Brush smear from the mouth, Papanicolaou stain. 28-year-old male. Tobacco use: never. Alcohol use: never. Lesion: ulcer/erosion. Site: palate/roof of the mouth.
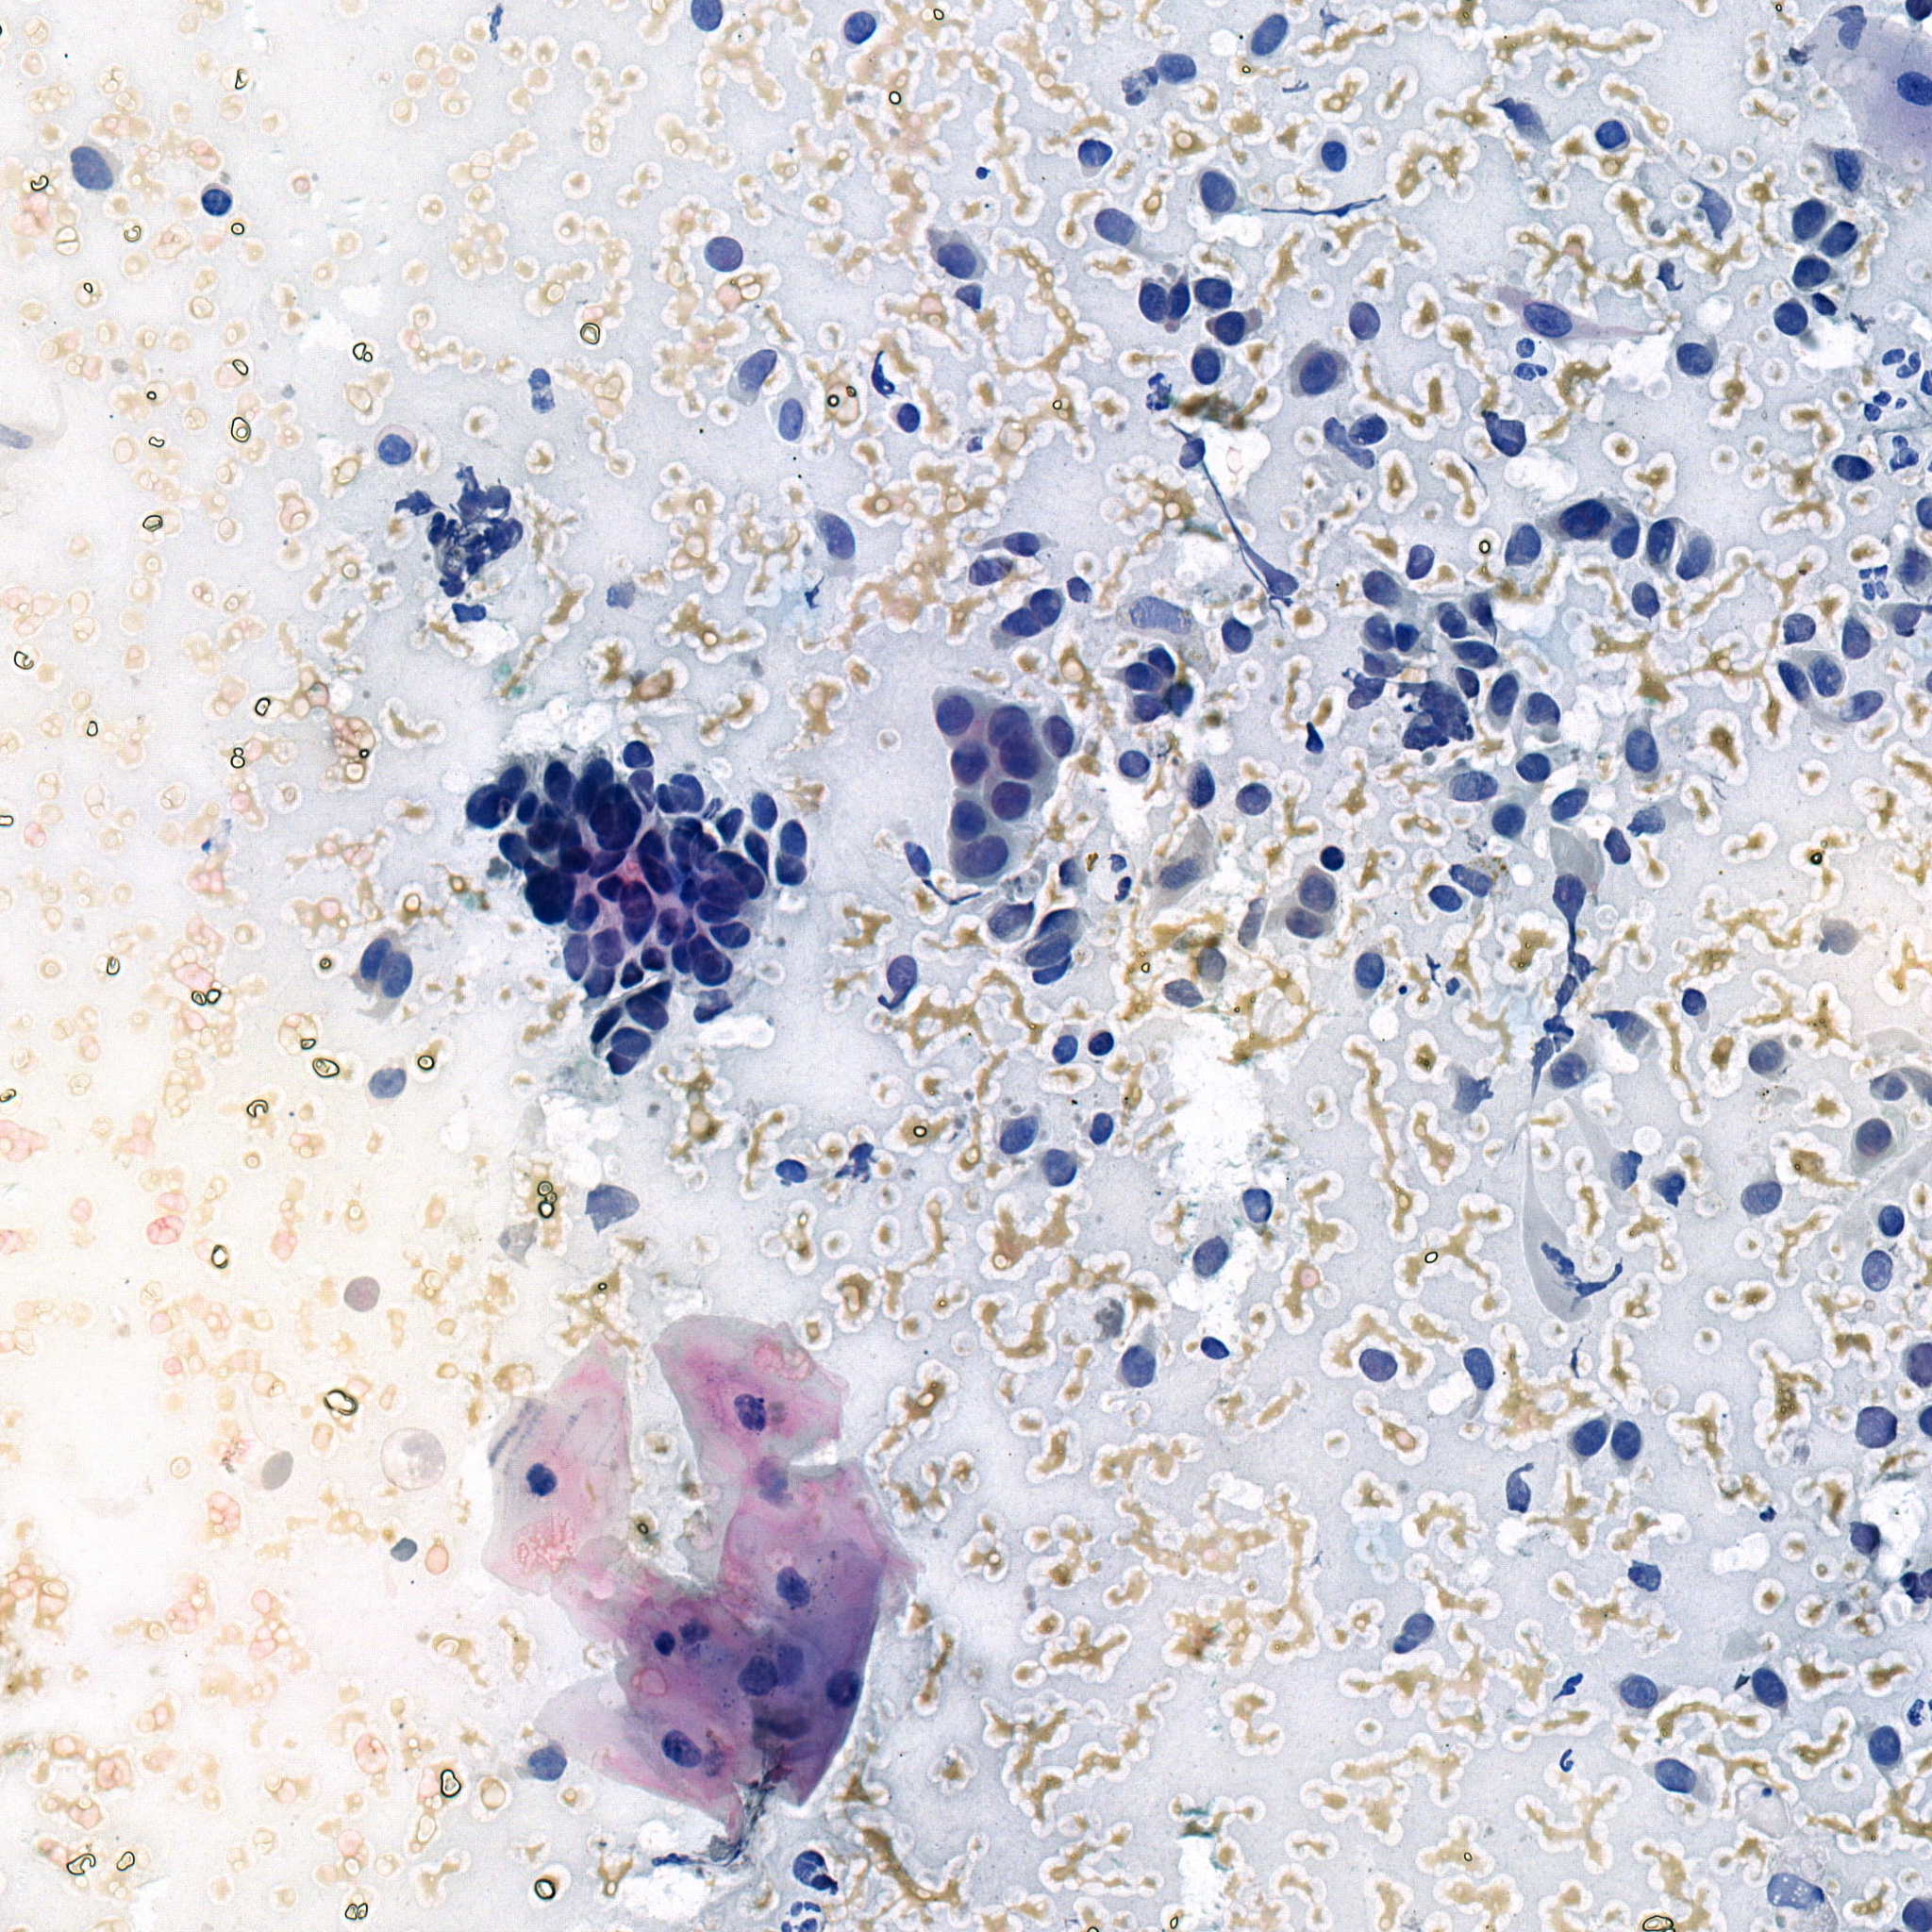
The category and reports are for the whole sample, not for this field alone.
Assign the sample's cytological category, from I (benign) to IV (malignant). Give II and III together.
Category II or III: changes from mild to suspicious, short of a definite malignant diagnosis.
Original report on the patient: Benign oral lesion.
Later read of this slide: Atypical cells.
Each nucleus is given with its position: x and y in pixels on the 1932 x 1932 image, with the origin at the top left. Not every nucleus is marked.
Nuclei: x=954, y=715; x=1012, y=726; x=1058, y=737; x=1020, y=757; x=969, y=763; x=1012, y=801; x=968, y=821; x=651, y=844; x=982, y=856; x=577, y=861; x=608, y=865; x=656, y=874; x=610, y=888; x=724, y=892; x=690, y=893; x=636, y=900; x=583, y=912; x=717, y=913; x=639, y=926; x=667, y=927; x=689, y=927; x=608, y=947; x=682, y=958; x=653, y=960; x=633, y=975